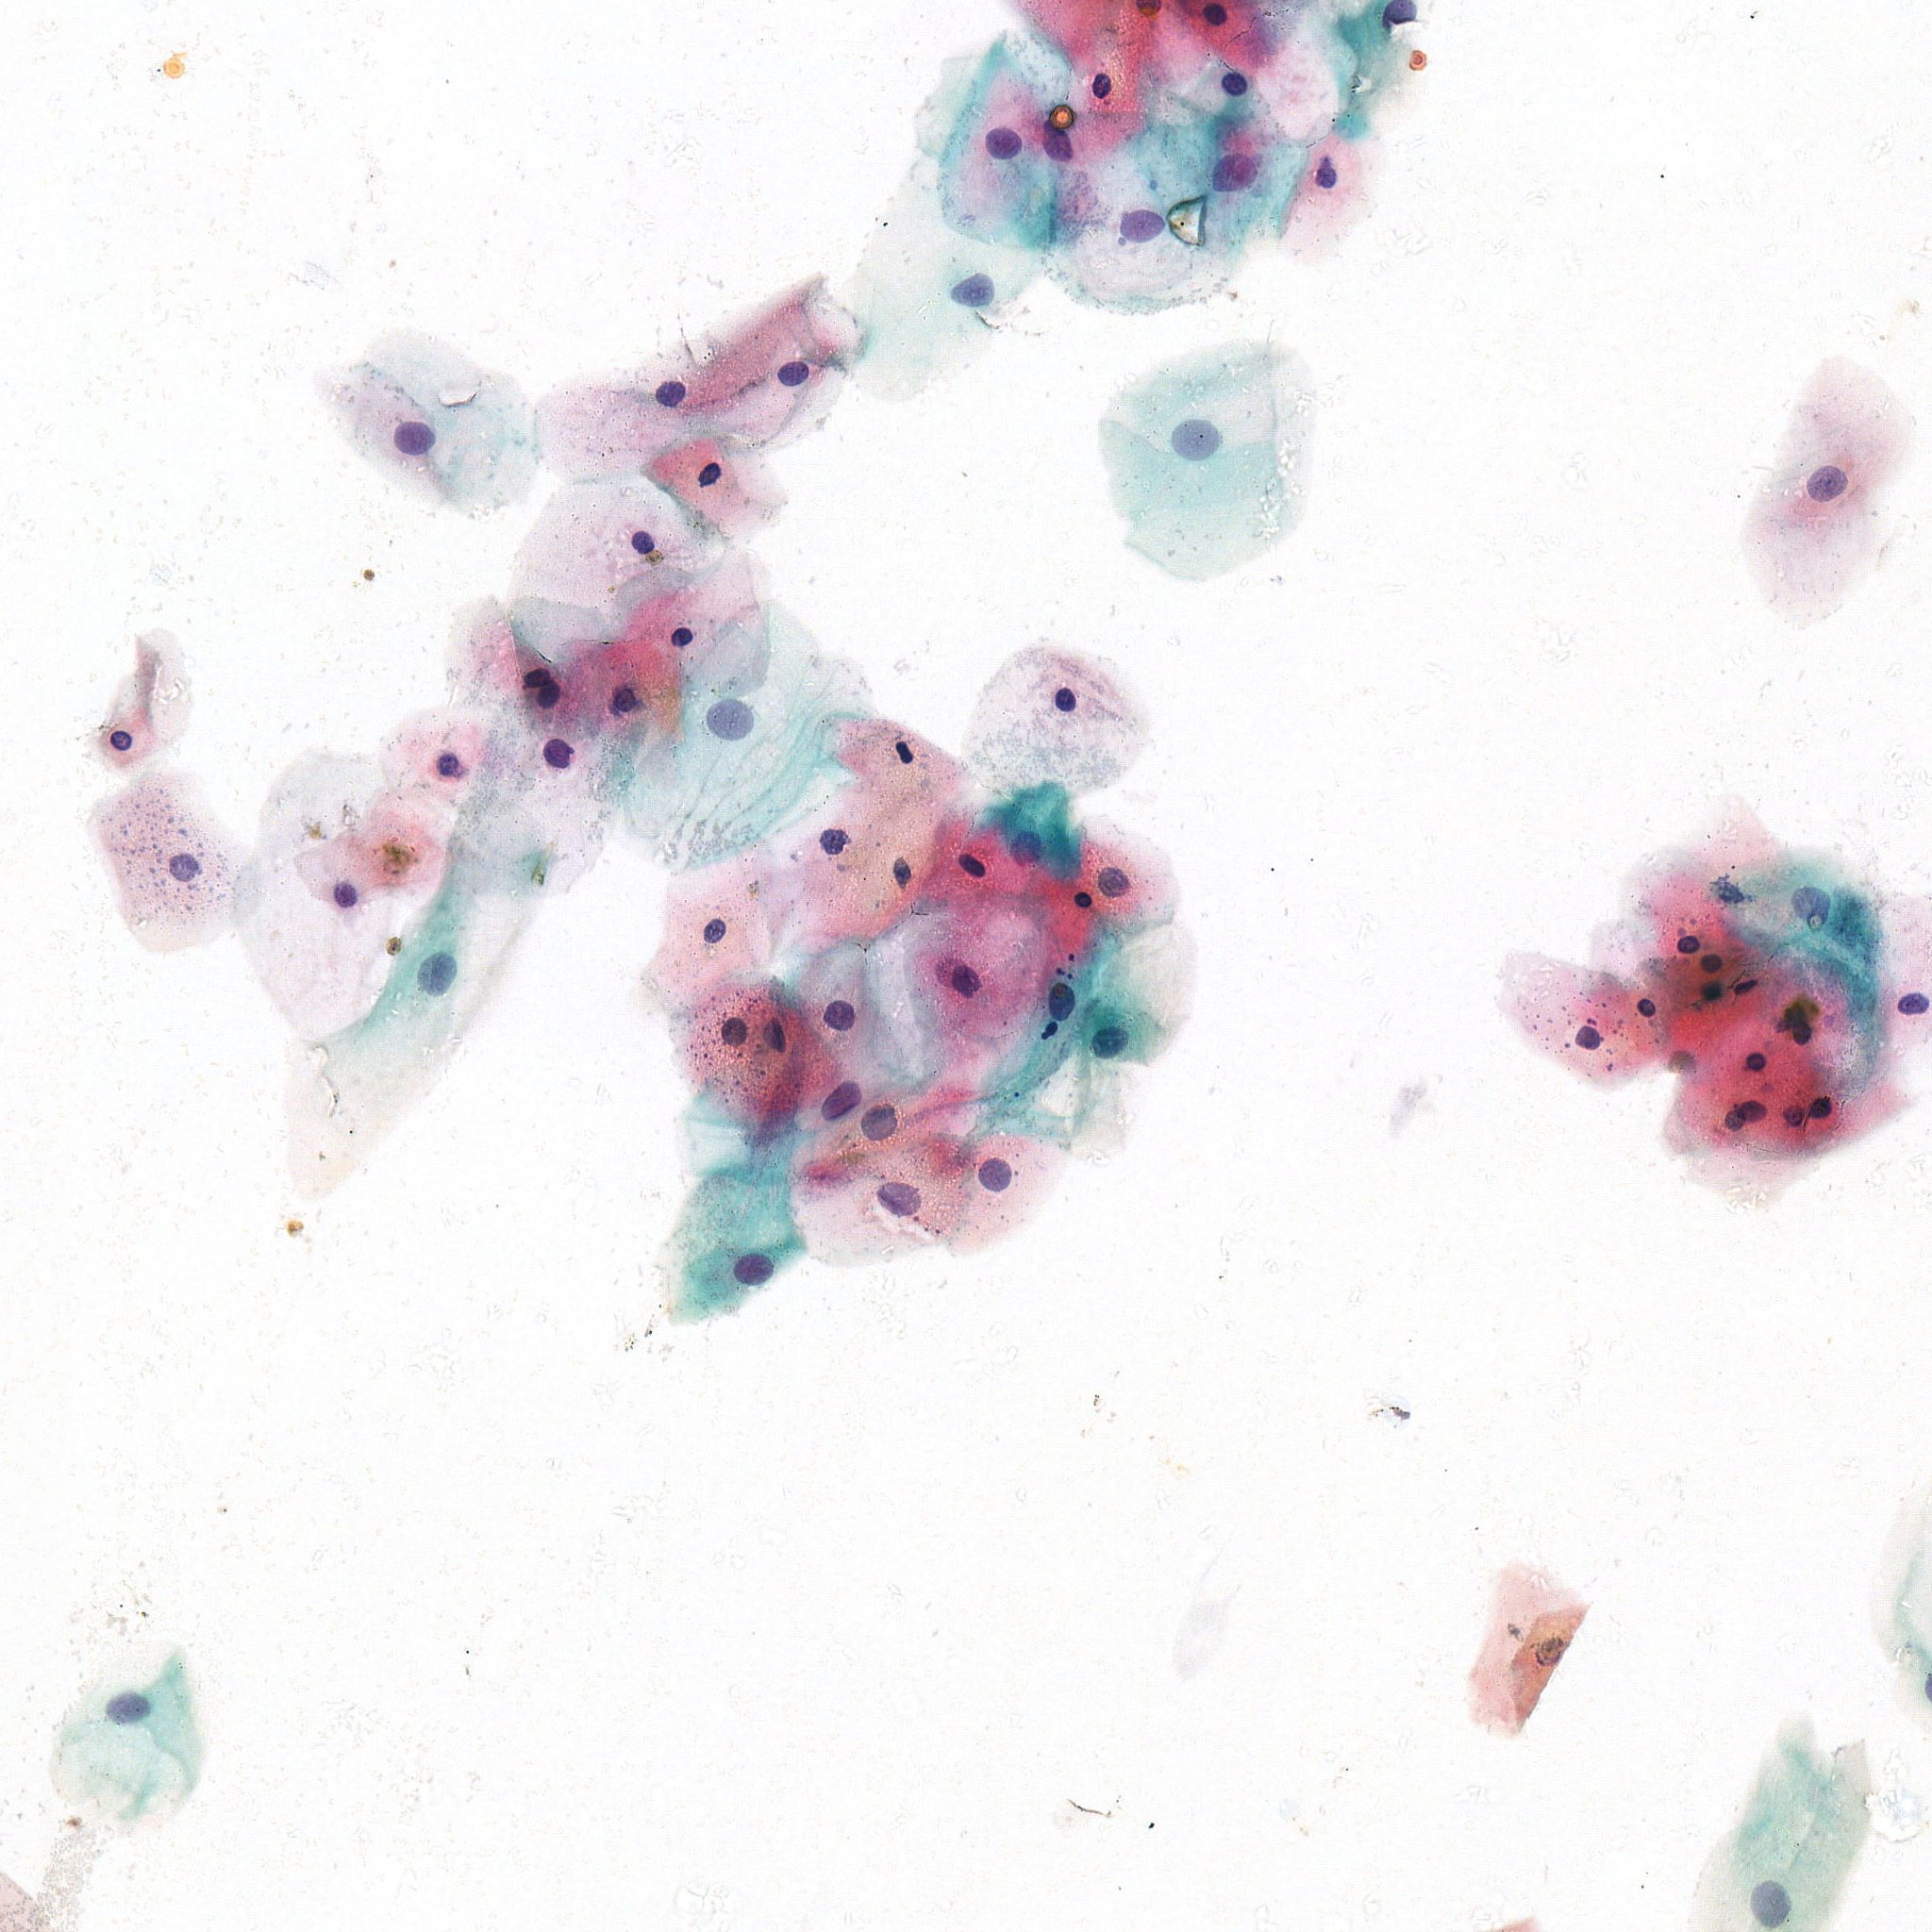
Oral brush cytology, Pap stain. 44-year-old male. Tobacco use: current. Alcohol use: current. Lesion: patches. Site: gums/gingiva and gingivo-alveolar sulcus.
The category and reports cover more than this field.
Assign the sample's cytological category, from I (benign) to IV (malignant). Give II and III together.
Category I: benign squamous cells without atypia.
Patient's initial cytology report: Absence of atypical or abnormal cells.
Review of this slide: Normal.
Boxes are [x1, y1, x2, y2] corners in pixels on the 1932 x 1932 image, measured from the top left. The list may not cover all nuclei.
Nuclei: [1135, 0, 1162, 16]; [1203, 3, 1227, 27]; [1384, 0, 1418, 30]; [1221, 73, 1248, 97]; [1091, 74, 1111, 99]; [1041, 119, 1074, 163]; [985, 126, 1022, 159]; [1316, 156, 1337, 188]; [1211, 152, 1257, 192]; [1121, 208, 1165, 242]; [950, 272, 995, 308]; [777, 360, 809, 388]; [654, 381, 685, 408]; [392, 421, 436, 456]; [1171, 418, 1222, 461]; [698, 461, 722, 488]; [1807, 465, 1848, 504]; [630, 530, 655, 556]; [671, 627, 694, 647]; [525, 668, 550, 689]; [538, 683, 559, 708]; [1055, 688, 1076, 712]; [611, 687, 640, 716]; [707, 699, 755, 741]; [110, 730, 132, 751]; [542, 739, 574, 768]; [439, 752, 459, 776]; [818, 828, 849, 856]; [1012, 831, 1041, 868]; [958, 854, 986, 877]; [169, 854, 199, 884]; [893, 858, 911, 890]; [1097, 866, 1131, 897]; [1710, 877, 1743, 905]; [333, 881, 358, 908]; [1074, 892, 1092, 908]; [1790, 887, 1829, 924]; [703, 918, 725, 943]; [1676, 936, 1700, 954]; [1700, 954, 1724, 974]; [935, 954, 964, 989]; [418, 952, 456, 997]; [952, 965, 982, 998]; [1700, 978, 1723, 1002]; [1049, 982, 1074, 1021]; [1898, 991, 1930, 1016]; [824, 1000, 856, 1031]; [721, 1017, 747, 1046]; [764, 1018, 786, 1053]; [1574, 1024, 1600, 1050]; [1091, 1027, 1129, 1060]; [1746, 1053, 1766, 1071]; [822, 1080, 861, 1122]; [1809, 1097, 1832, 1119]; [1741, 1101, 1768, 1123]; [1784, 1105, 1805, 1127]; [1724, 1108, 1743, 1131]; [862, 1103, 897, 1141]; [977, 1158, 1012, 1192]; [875, 1183, 921, 1215]; [733, 1254, 773, 1287]; [106, 1694, 150, 1724]; [1752, 1882, 1791, 1928]